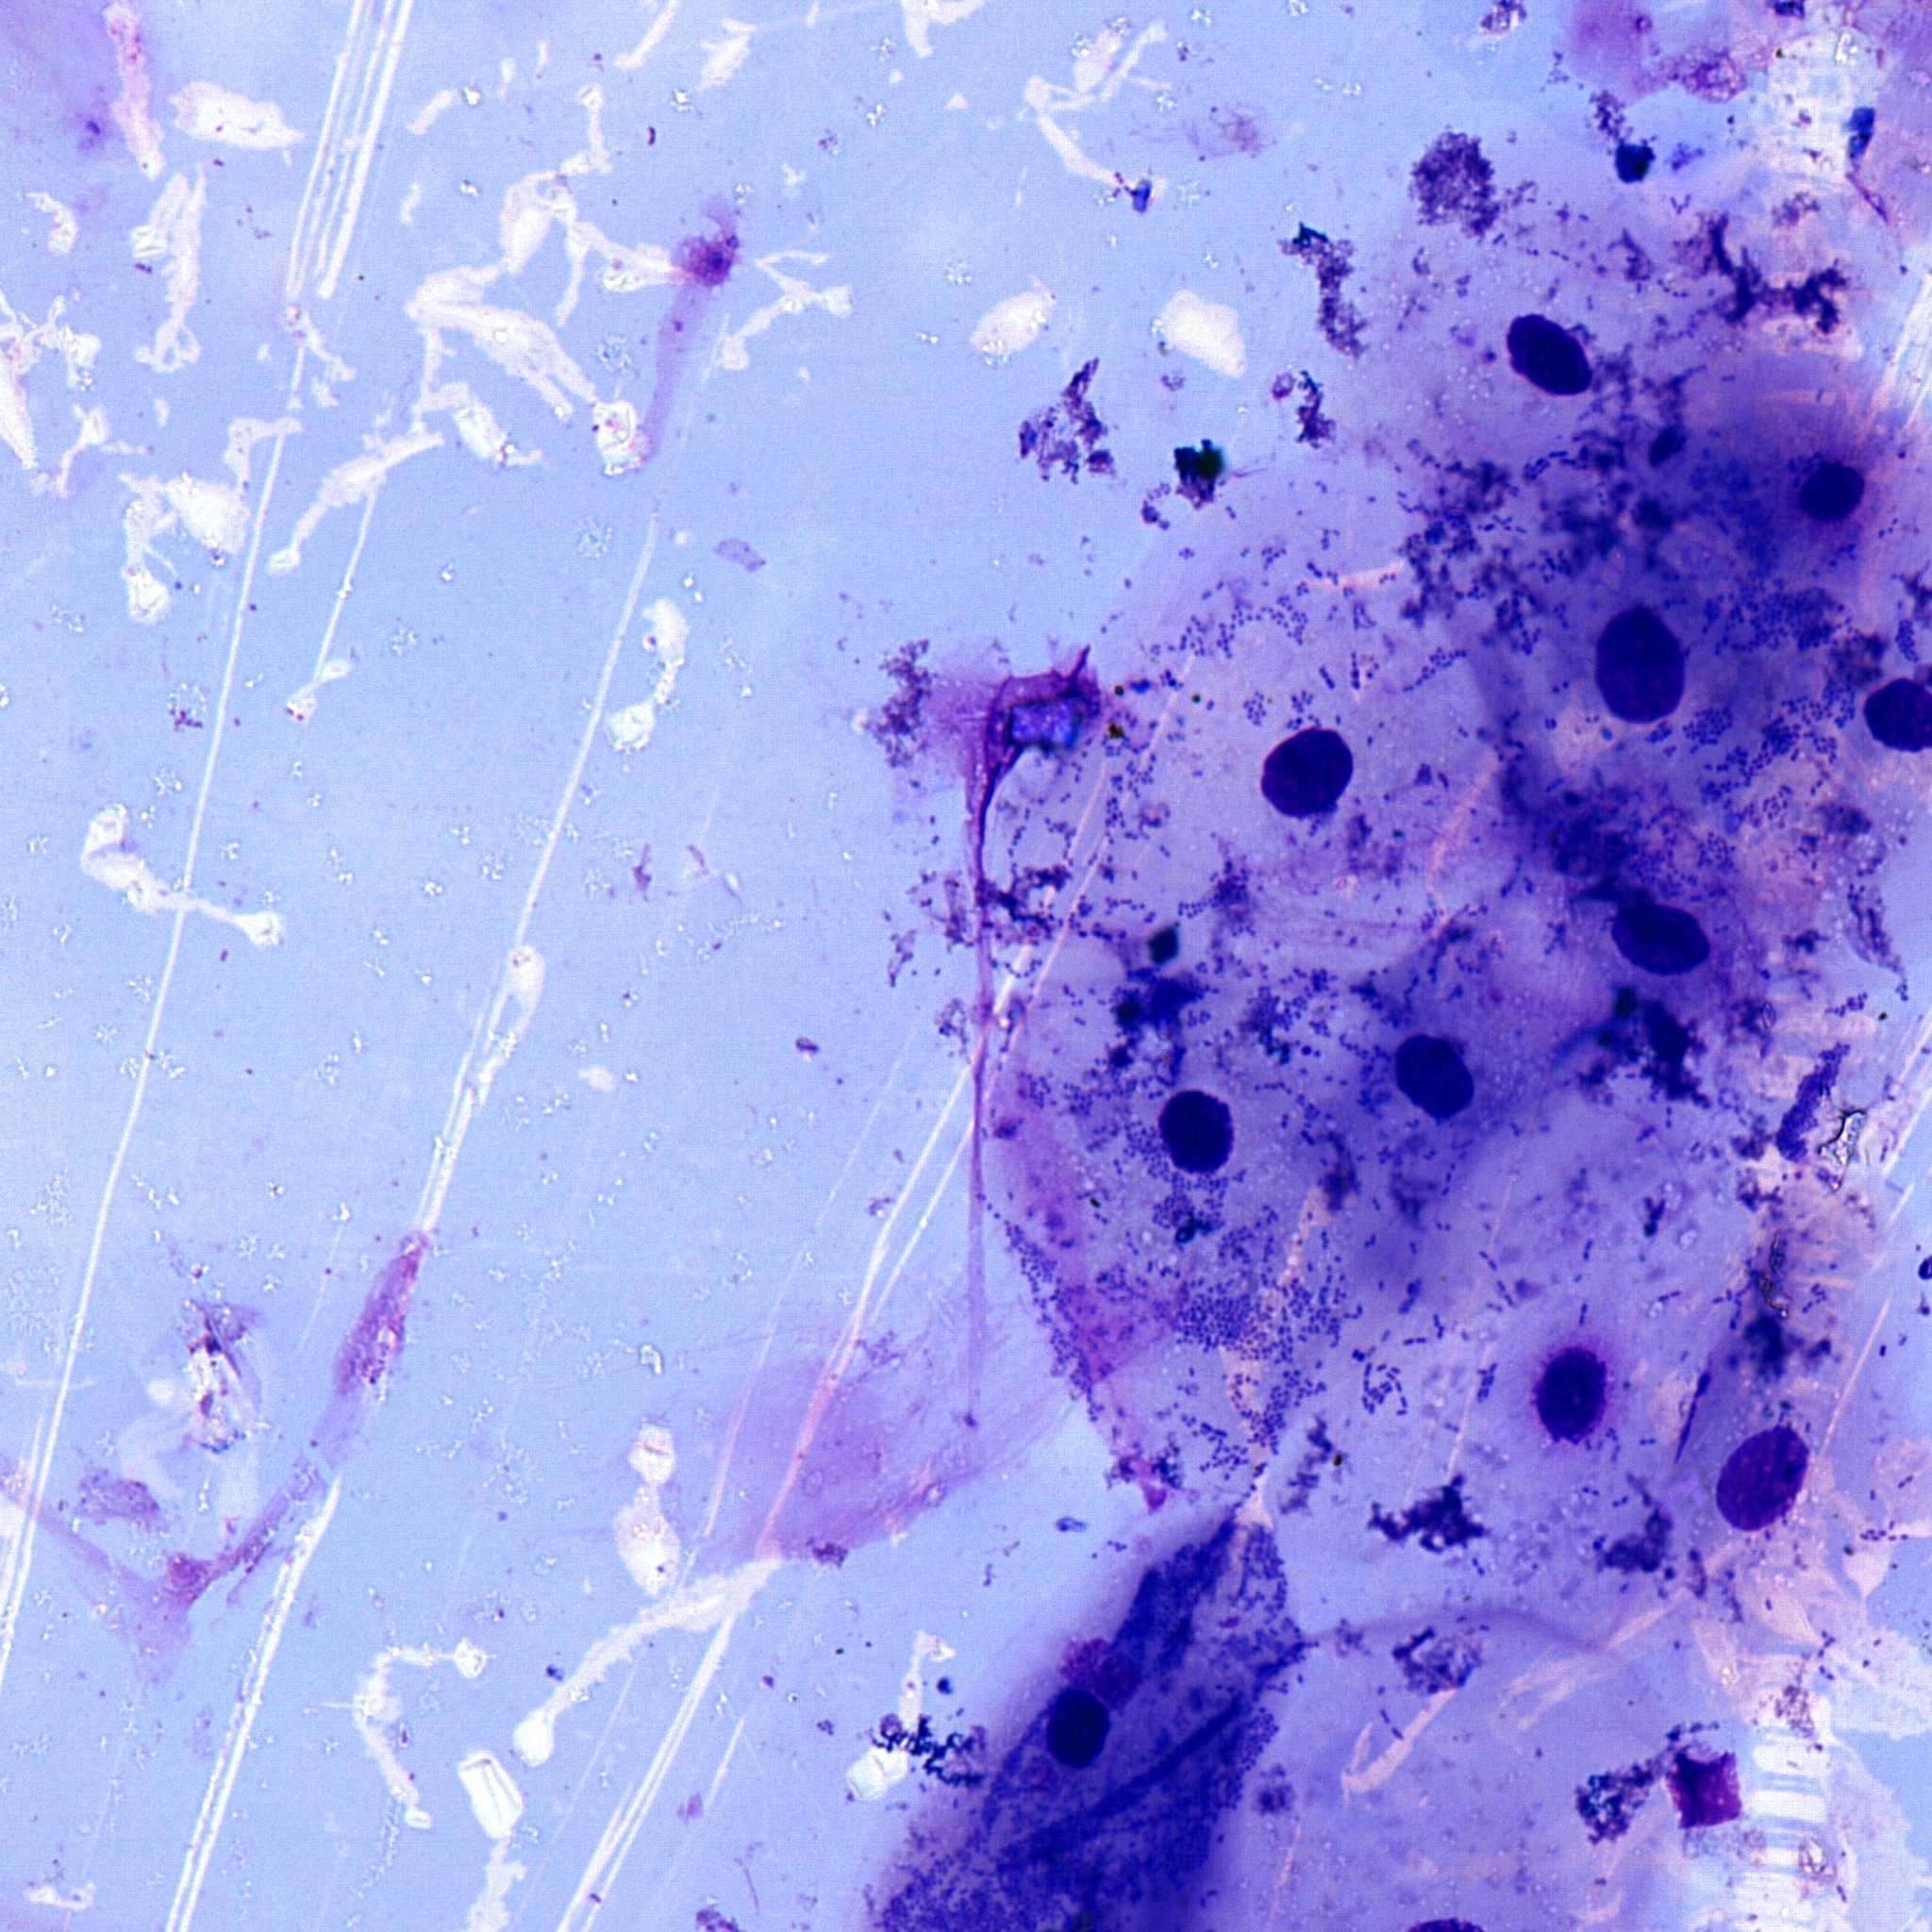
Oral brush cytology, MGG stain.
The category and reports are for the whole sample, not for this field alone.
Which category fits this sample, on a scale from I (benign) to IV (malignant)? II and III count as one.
Category II or III: mild changes up to atypical or suspicious cells, not definitely malignant.
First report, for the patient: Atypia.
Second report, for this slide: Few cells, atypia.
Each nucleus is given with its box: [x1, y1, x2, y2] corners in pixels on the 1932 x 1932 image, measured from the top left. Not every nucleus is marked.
Nuclei: [1506, 313, 1592, 395]; [1798, 461, 1865, 521]; [1863, 678, 1931, 751]; [1260, 727, 1353, 818]; [1611, 891, 1709, 974]; [1393, 1034, 1474, 1120]; [1158, 1090, 1233, 1173]; [1534, 1346, 1607, 1442]; [1715, 1424, 1808, 1530]; [1045, 1688, 1109, 1768]